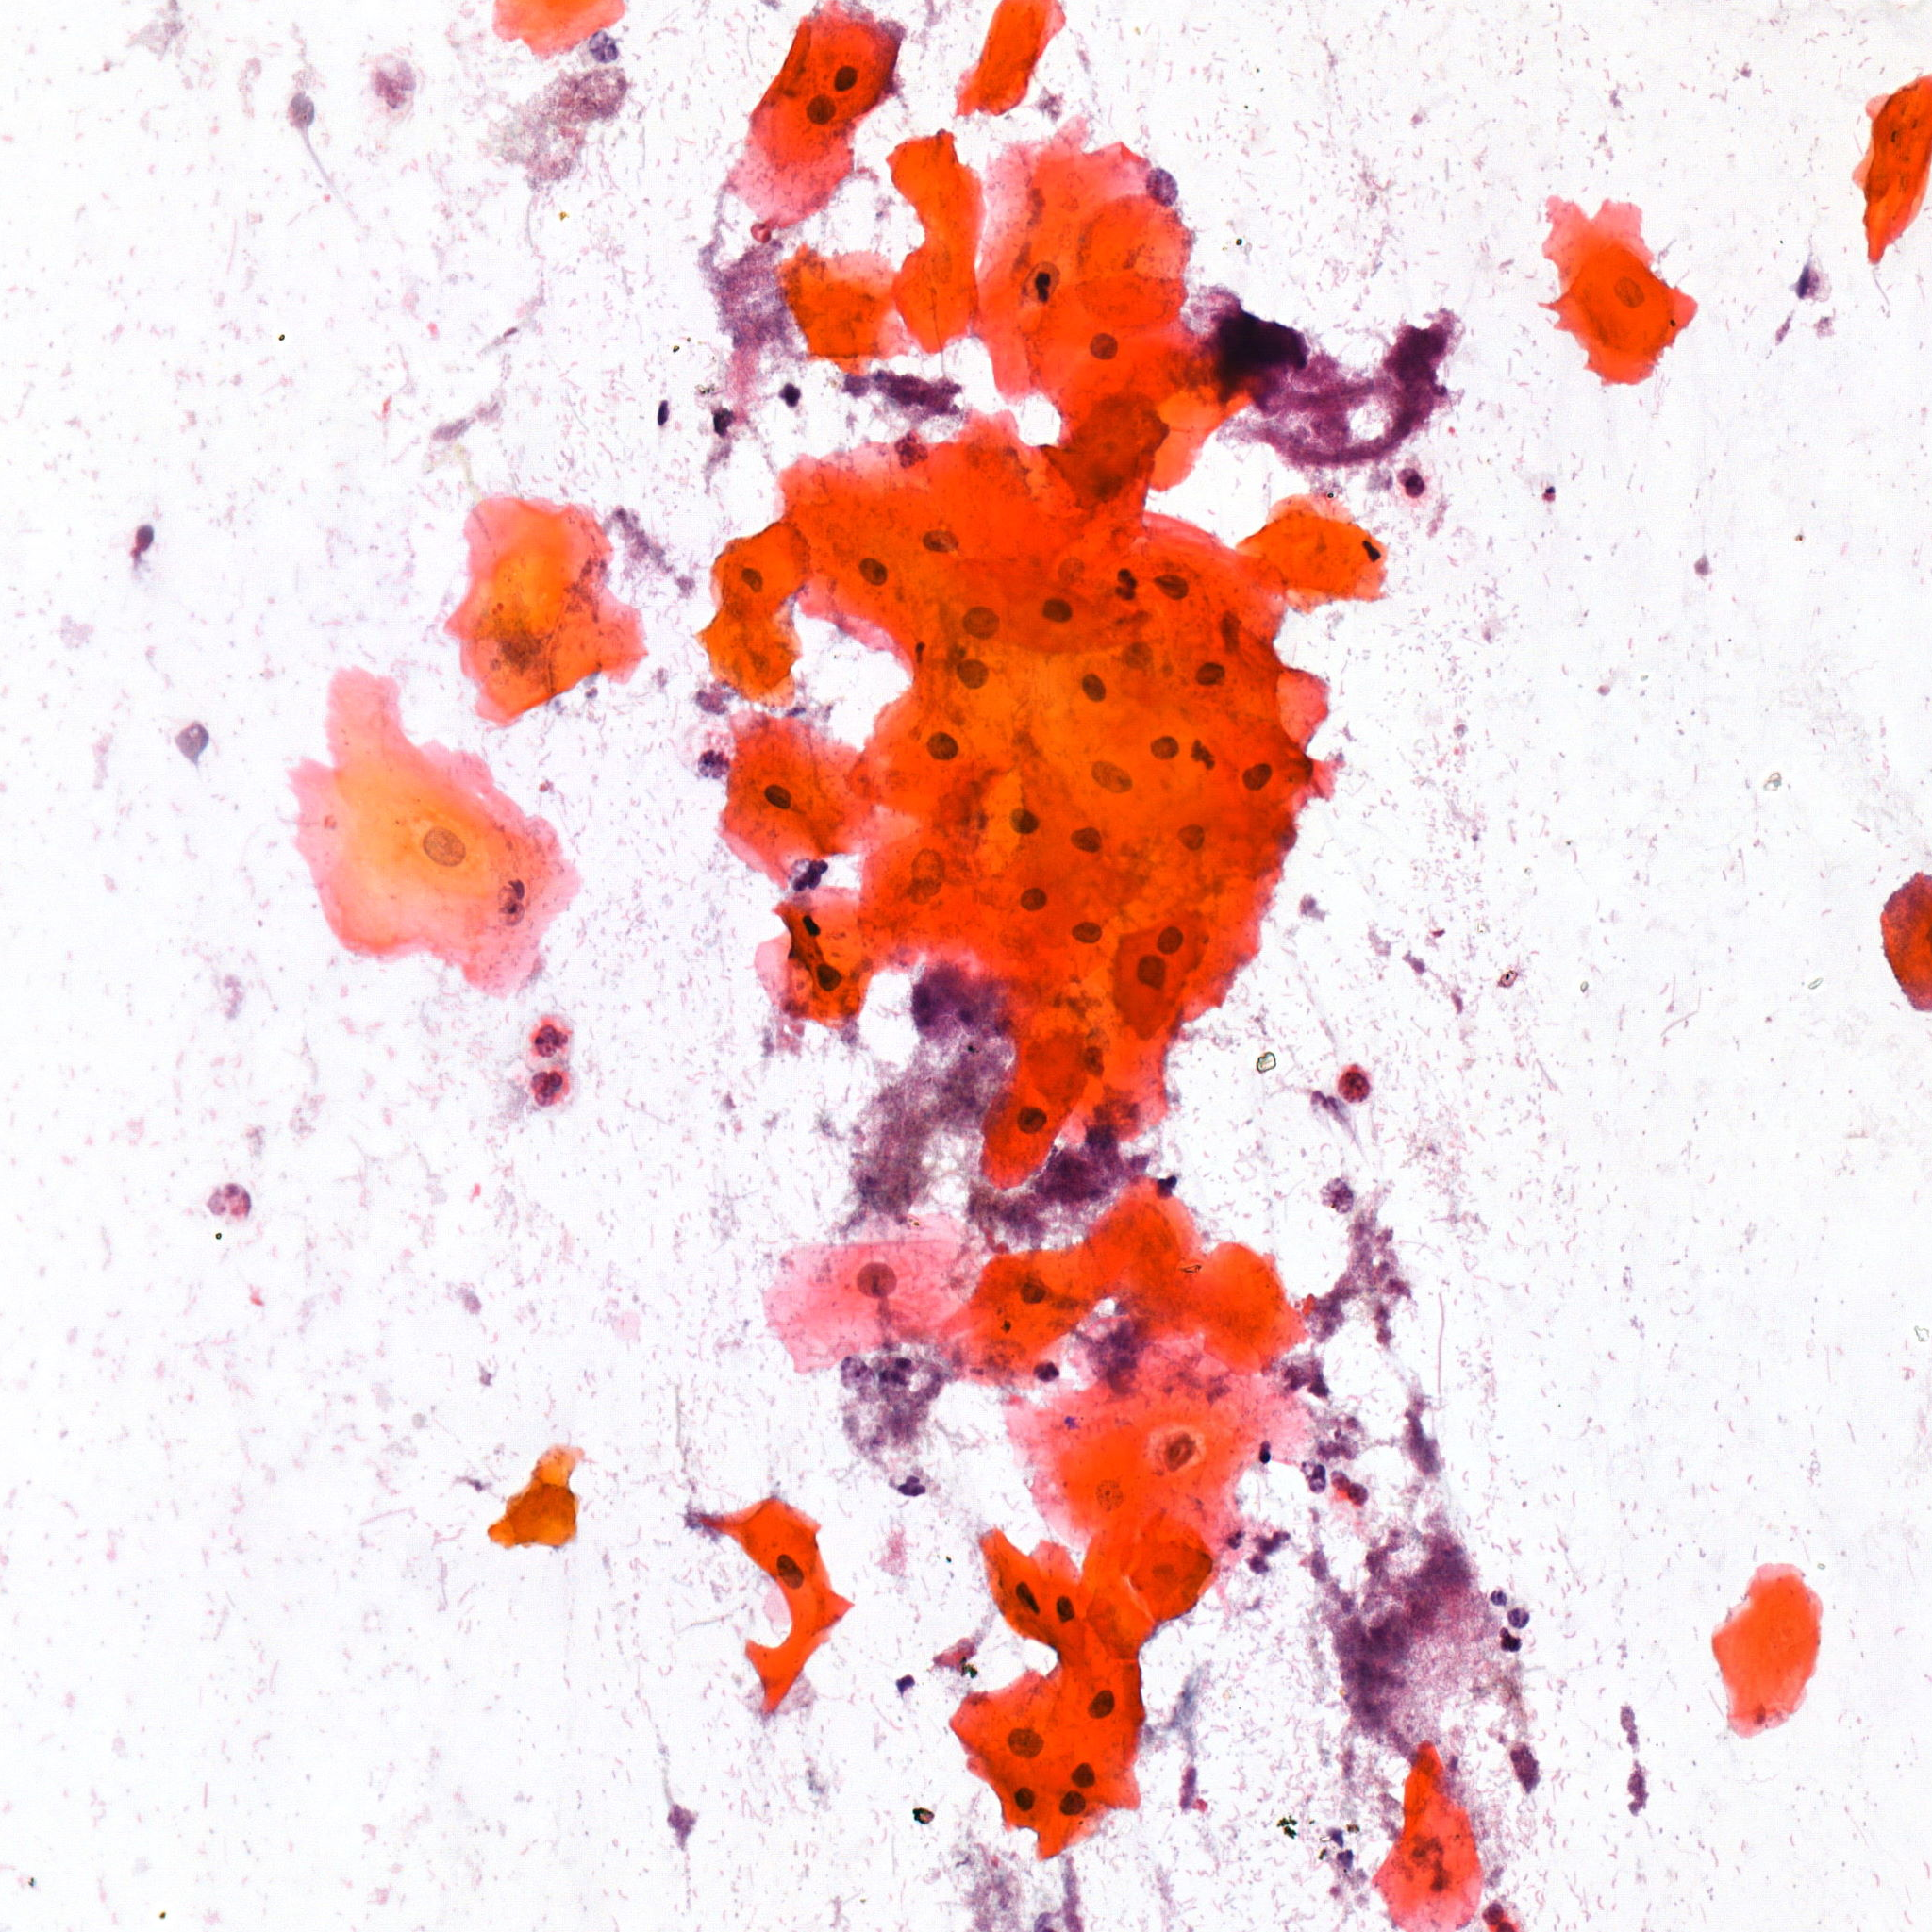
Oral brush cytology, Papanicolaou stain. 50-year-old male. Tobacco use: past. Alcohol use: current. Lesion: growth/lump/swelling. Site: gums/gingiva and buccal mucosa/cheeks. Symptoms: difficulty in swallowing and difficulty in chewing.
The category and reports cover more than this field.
Sample category I (scale I to IV): normal or benign squamous epithelial cells, no cytological atypia.
First report, for the patient: Focal dense lymphocytic infiltrate with fibrosis.
Second report, for this slide: Normal, cluster.
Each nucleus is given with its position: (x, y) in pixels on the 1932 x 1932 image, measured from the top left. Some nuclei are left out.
Nuclei: (845, 79); (819, 109); (941, 266); (1630, 292); (1103, 346); (939, 541); (1071, 570); (873, 571); (751, 581); (1171, 588); (1058, 611); (981, 623); (1138, 655); (974, 673); (1210, 675); (1093, 687); (942, 746); (1164, 748); (1111, 777); (1257, 777); (778, 796); (1024, 820); (1191, 836); (1086, 840); (445, 848); (928, 877); (1033, 899); (1086, 933); (1171, 940); (1151, 971); (1094, 1061); (1033, 1120); (876, 1281); (1033, 1292); (1179, 1452); (1109, 1497); (791, 1571); (1066, 1609); (1102, 1704); (1024, 1744); (1084, 1775); (1025, 1799); (1073, 1803)